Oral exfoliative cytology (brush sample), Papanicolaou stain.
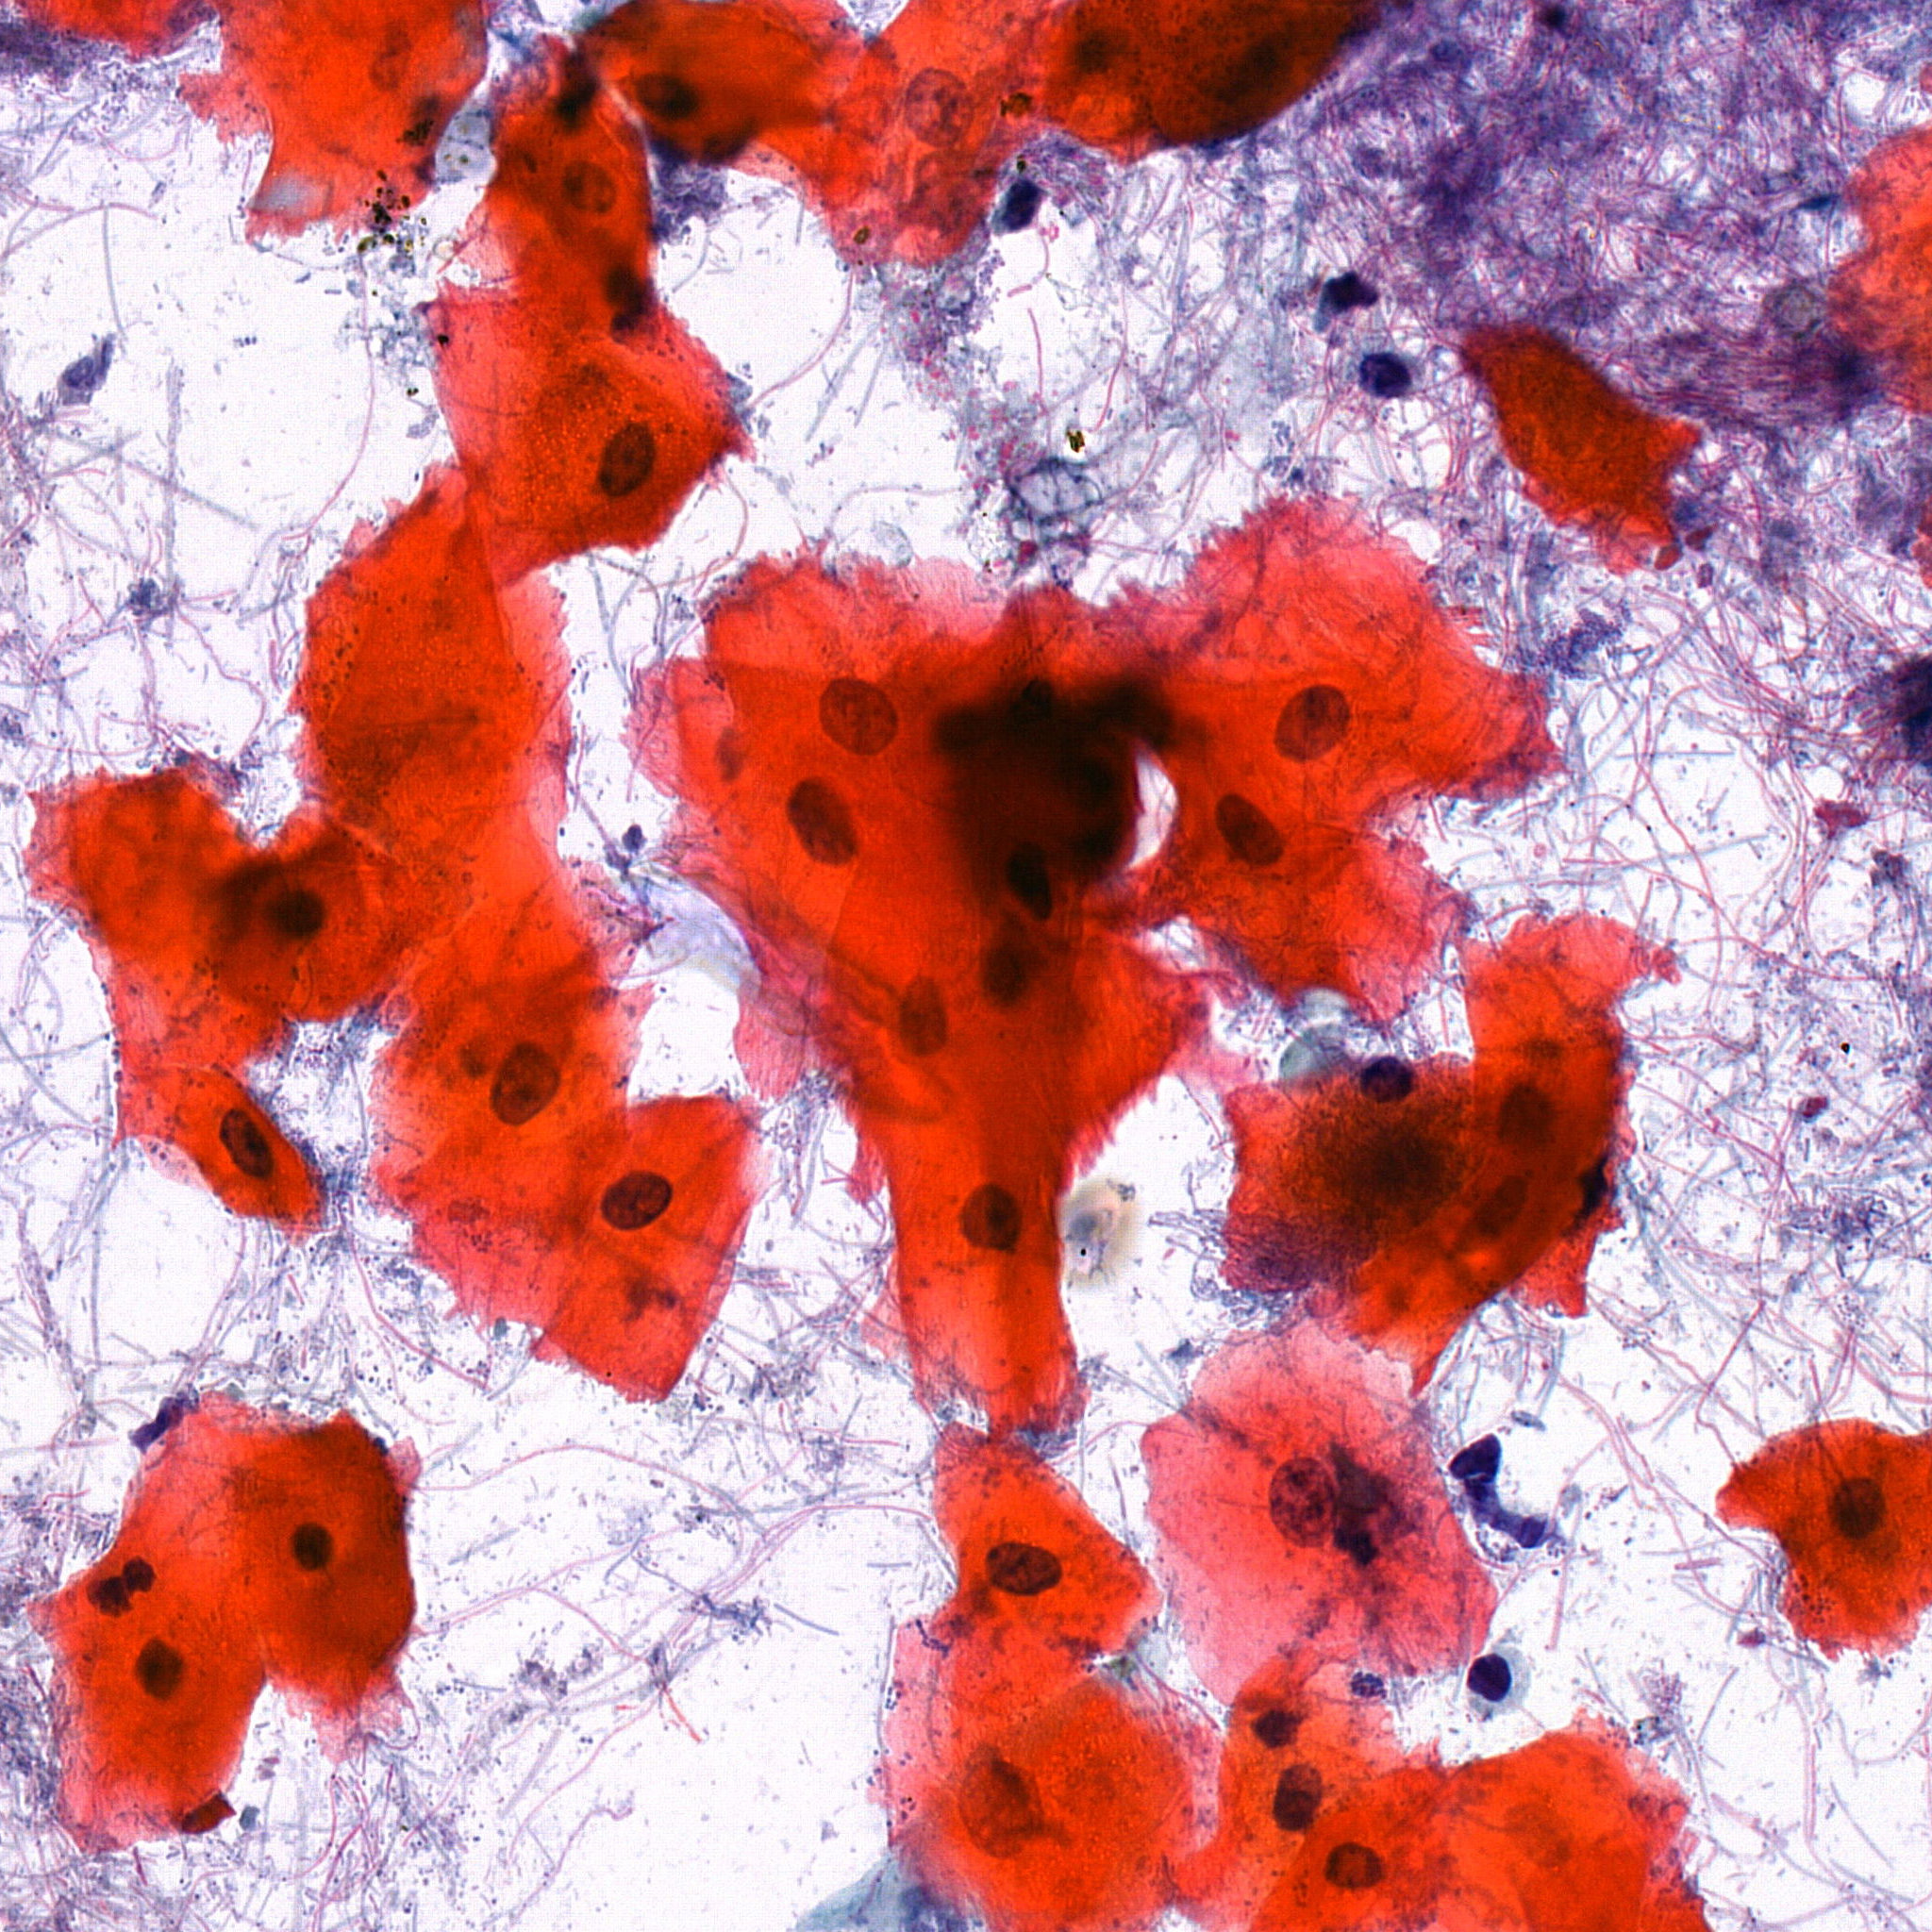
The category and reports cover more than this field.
The sample was graded category II or III on a scale from I to IV: mild changes up to atypical or suspicious cells, not definitely malignant.
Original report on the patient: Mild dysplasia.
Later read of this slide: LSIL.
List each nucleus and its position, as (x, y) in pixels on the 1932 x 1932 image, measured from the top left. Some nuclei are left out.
Nuclei: (629, 462); (858, 716); (1312, 723); (822, 822); (1250, 830); (1010, 957); (924, 1016); (525, 1083); (246, 1142); (636, 1200); (990, 1216); (1301, 1499); (313, 1546); (1023, 1568); (160, 1668); (1356, 1865)